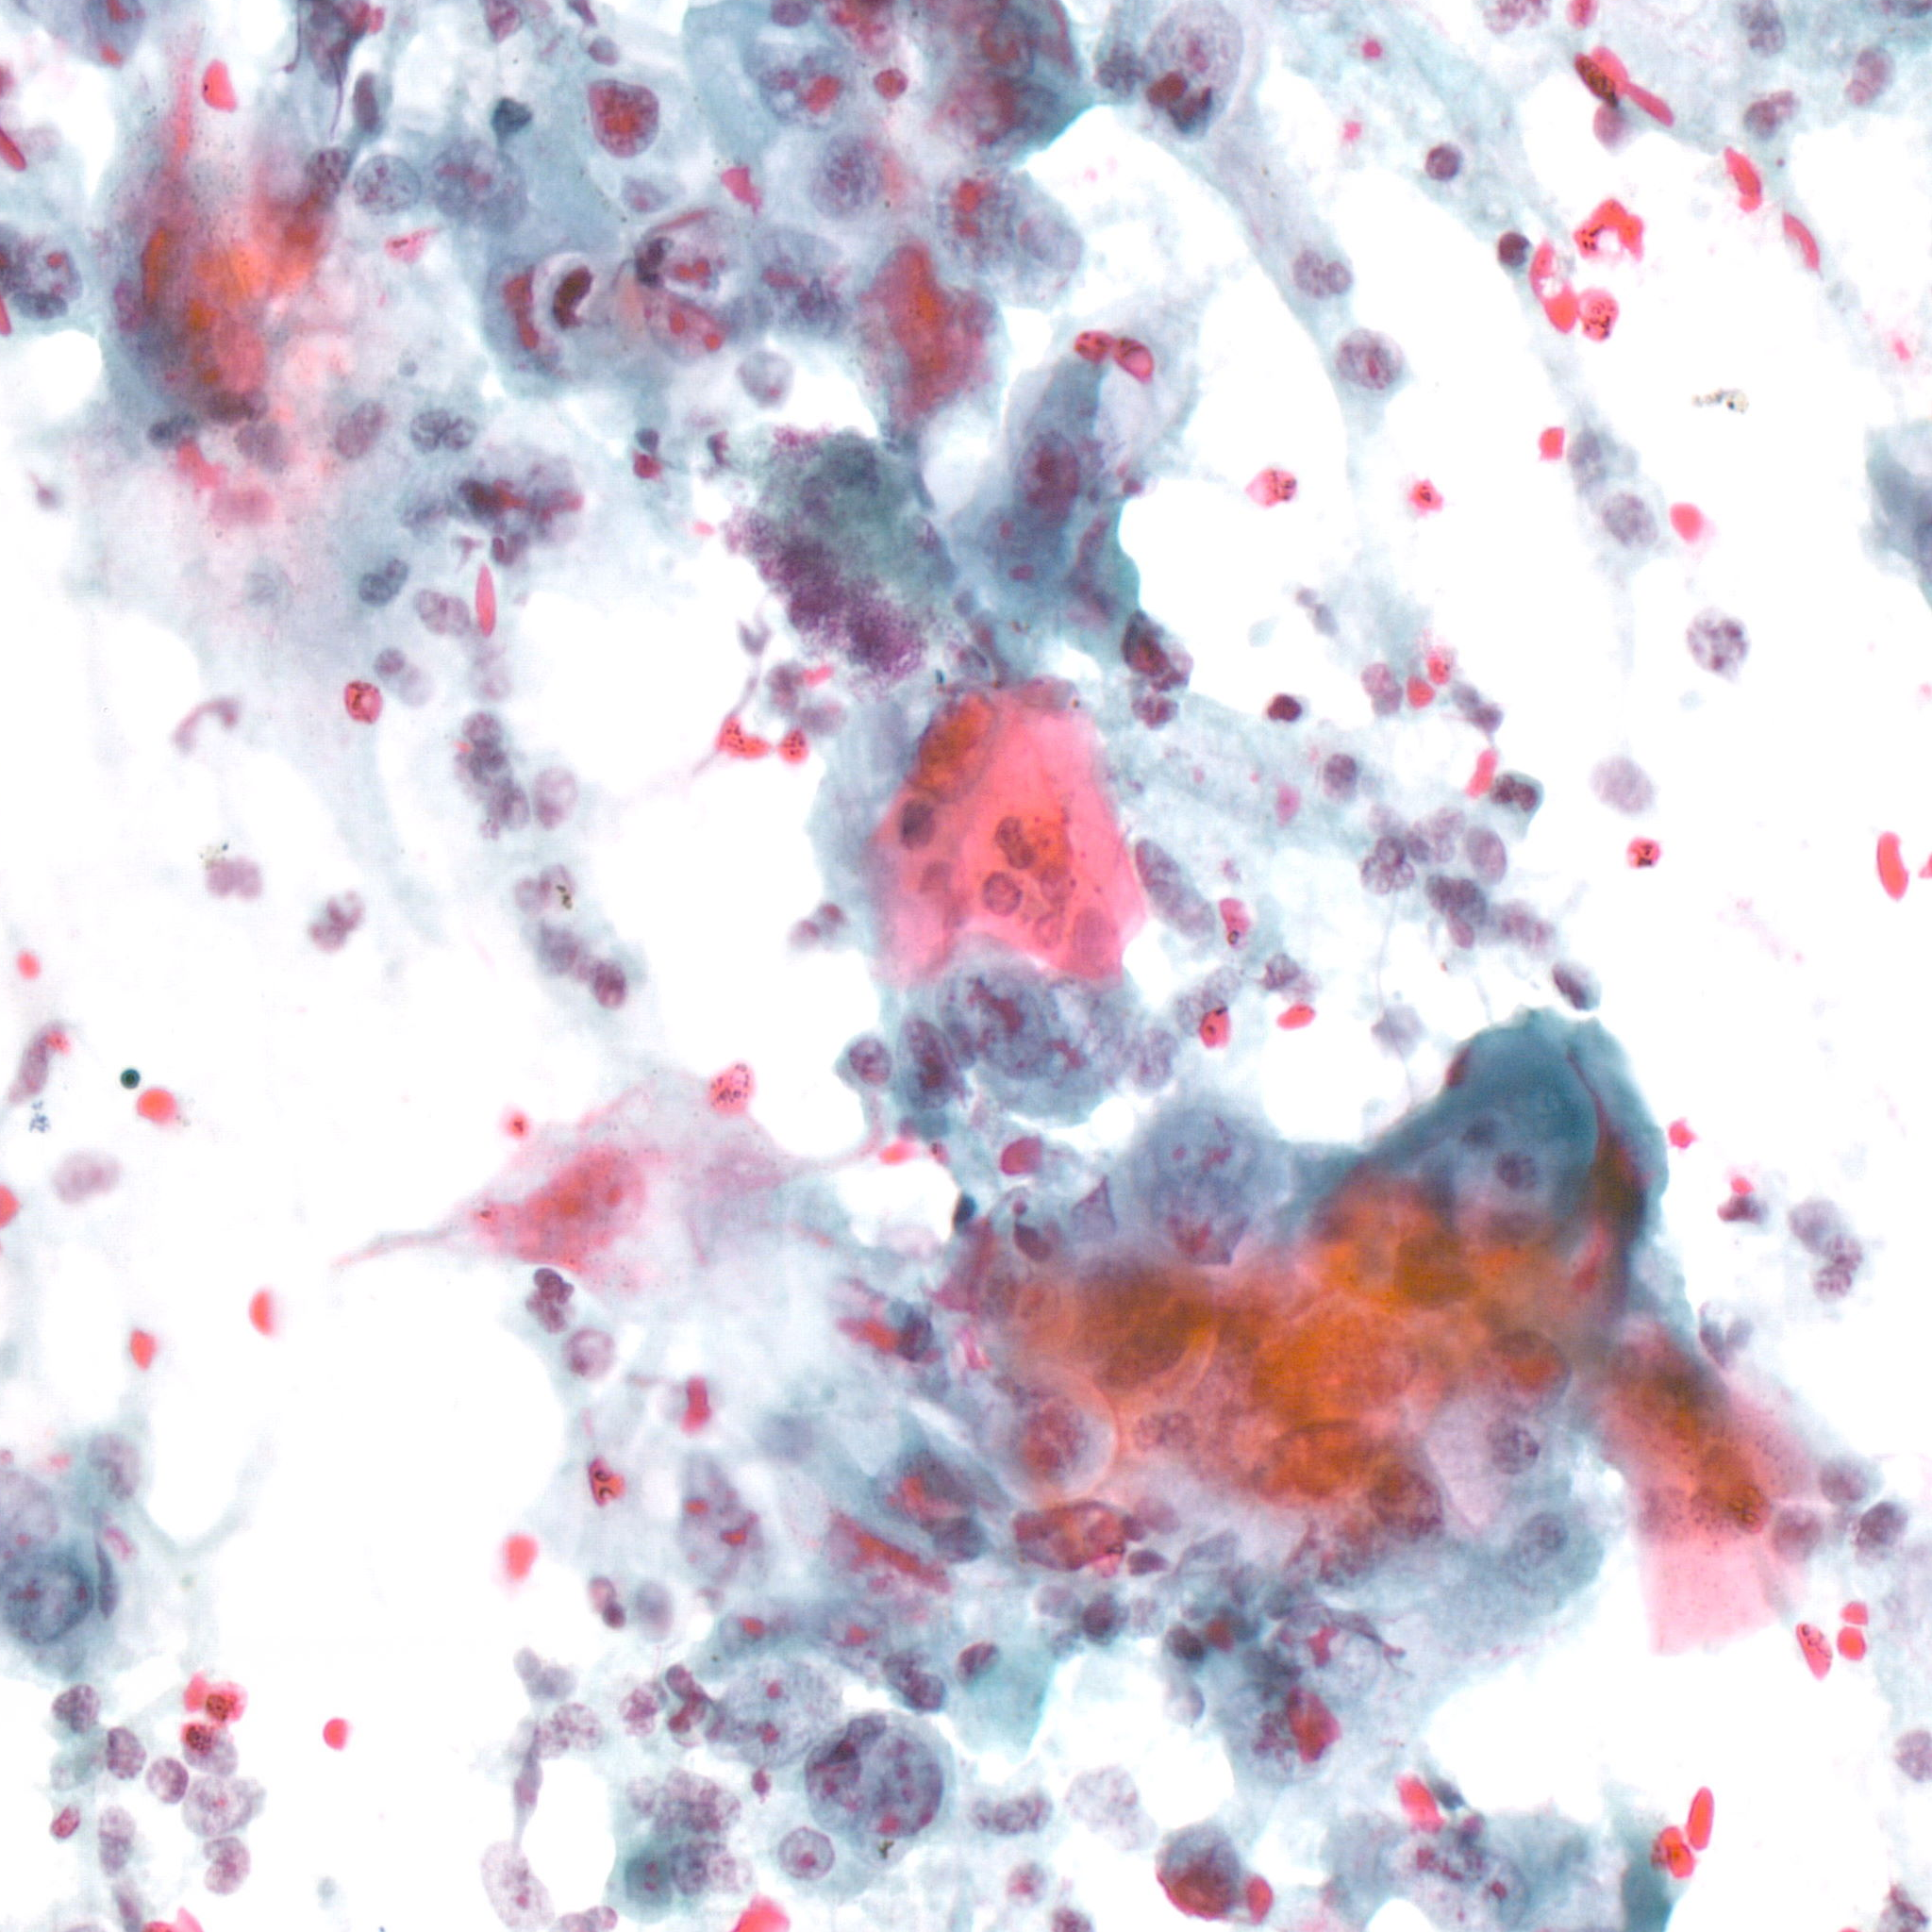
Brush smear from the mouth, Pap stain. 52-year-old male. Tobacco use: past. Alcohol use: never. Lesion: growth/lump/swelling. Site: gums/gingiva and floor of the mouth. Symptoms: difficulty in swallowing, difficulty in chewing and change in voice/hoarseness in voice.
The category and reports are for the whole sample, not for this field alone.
Sample category IV (scale I to IV): malignant cells.
Patient's initial cytology report: Squamous cell carcinoma.
Review of this slide: Cell scant, binucleation, crumpled chromatin visible; SCC.
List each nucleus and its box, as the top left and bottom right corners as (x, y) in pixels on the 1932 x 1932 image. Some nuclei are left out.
Nuclei: (1142, 0), (1243, 142); (591, 79), (658, 158); (306, 147), (351, 206); (357, 155), (420, 211); (430, 144), (523, 231); (1024, 431), (1077, 521); (902, 1024), (963, 1108); (1024, 1397), (1088, 1474); (1779, 1505), (1822, 1559); (705, 1667), (836, 1764); (779, 1829), (834, 1879)